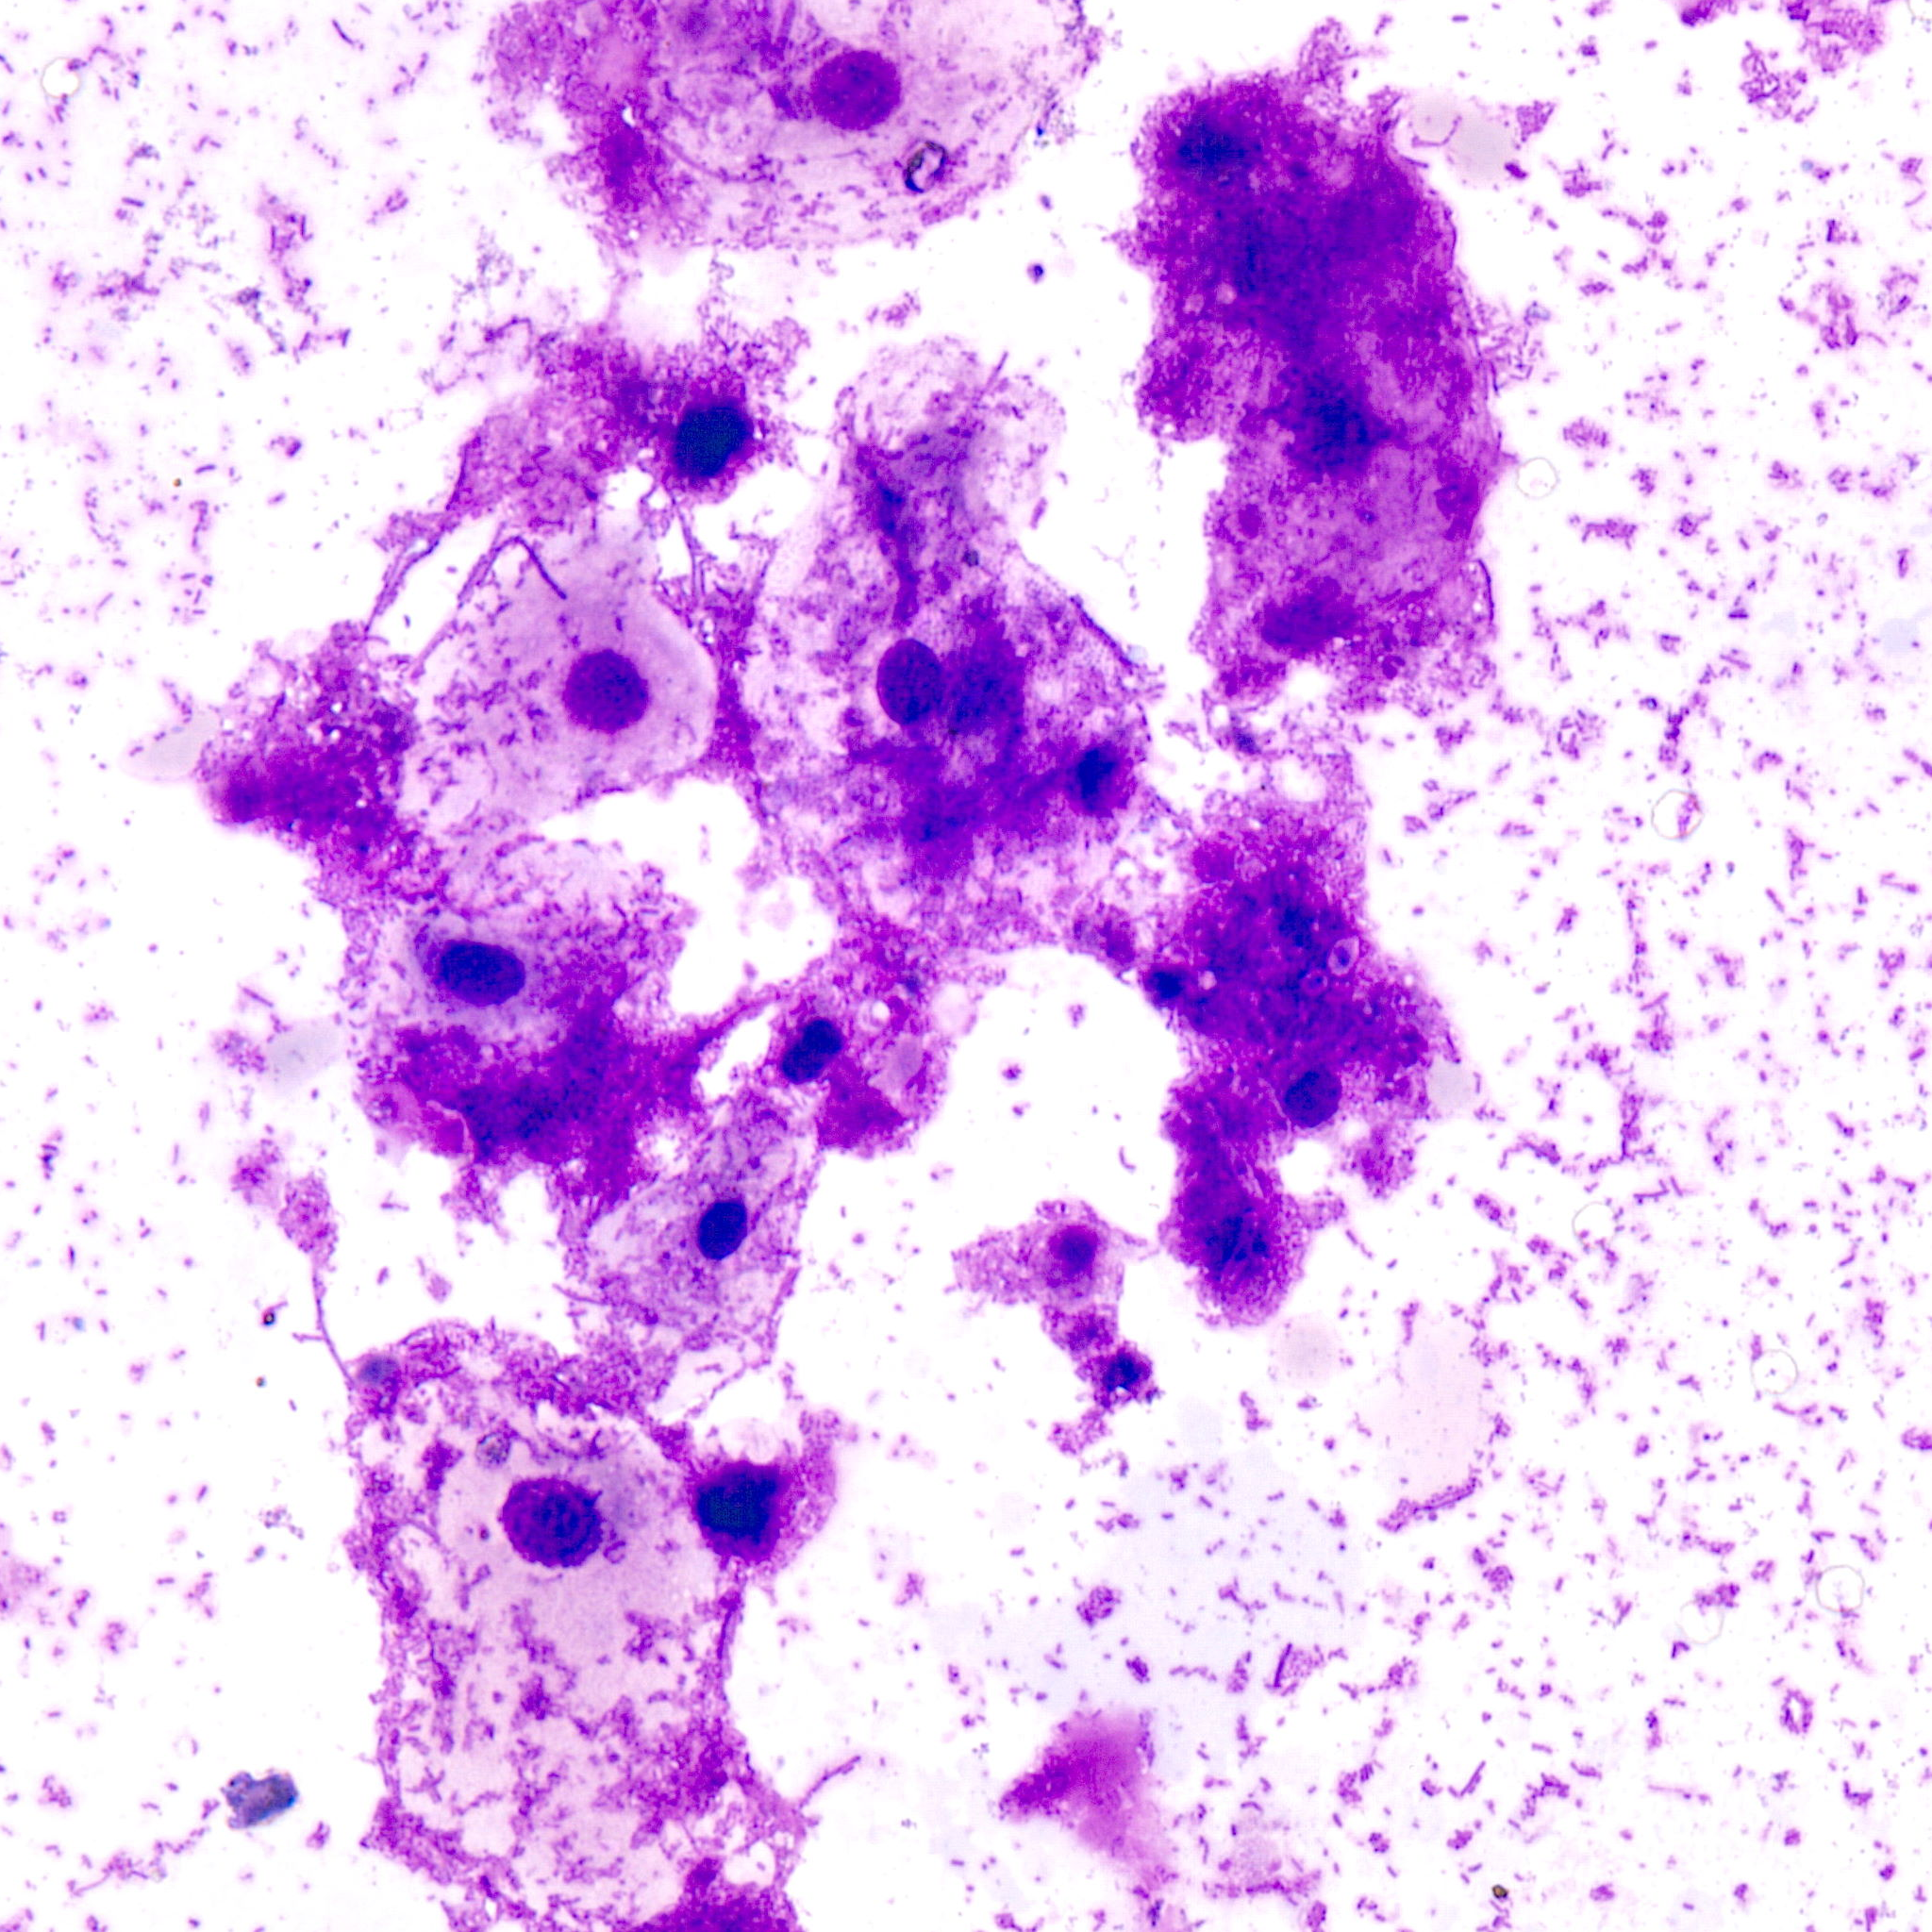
Brush smear from the mouth, May-Grünwald-Giemsa stain.
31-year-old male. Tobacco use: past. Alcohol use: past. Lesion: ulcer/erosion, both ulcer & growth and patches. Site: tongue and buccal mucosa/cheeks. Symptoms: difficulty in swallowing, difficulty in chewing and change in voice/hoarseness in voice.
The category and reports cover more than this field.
Sample category II or III (scale I to IV): changes from mild to suspicious, short of a definite malignant diagnosis.
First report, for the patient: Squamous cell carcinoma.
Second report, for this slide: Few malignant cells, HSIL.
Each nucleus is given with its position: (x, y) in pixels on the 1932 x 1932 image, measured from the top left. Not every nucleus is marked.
Nuclei: (858, 89); (713, 442); (910, 682); (602, 691); (483, 973); (1314, 1098); (722, 1229); (550, 1522); (1689, 1905)